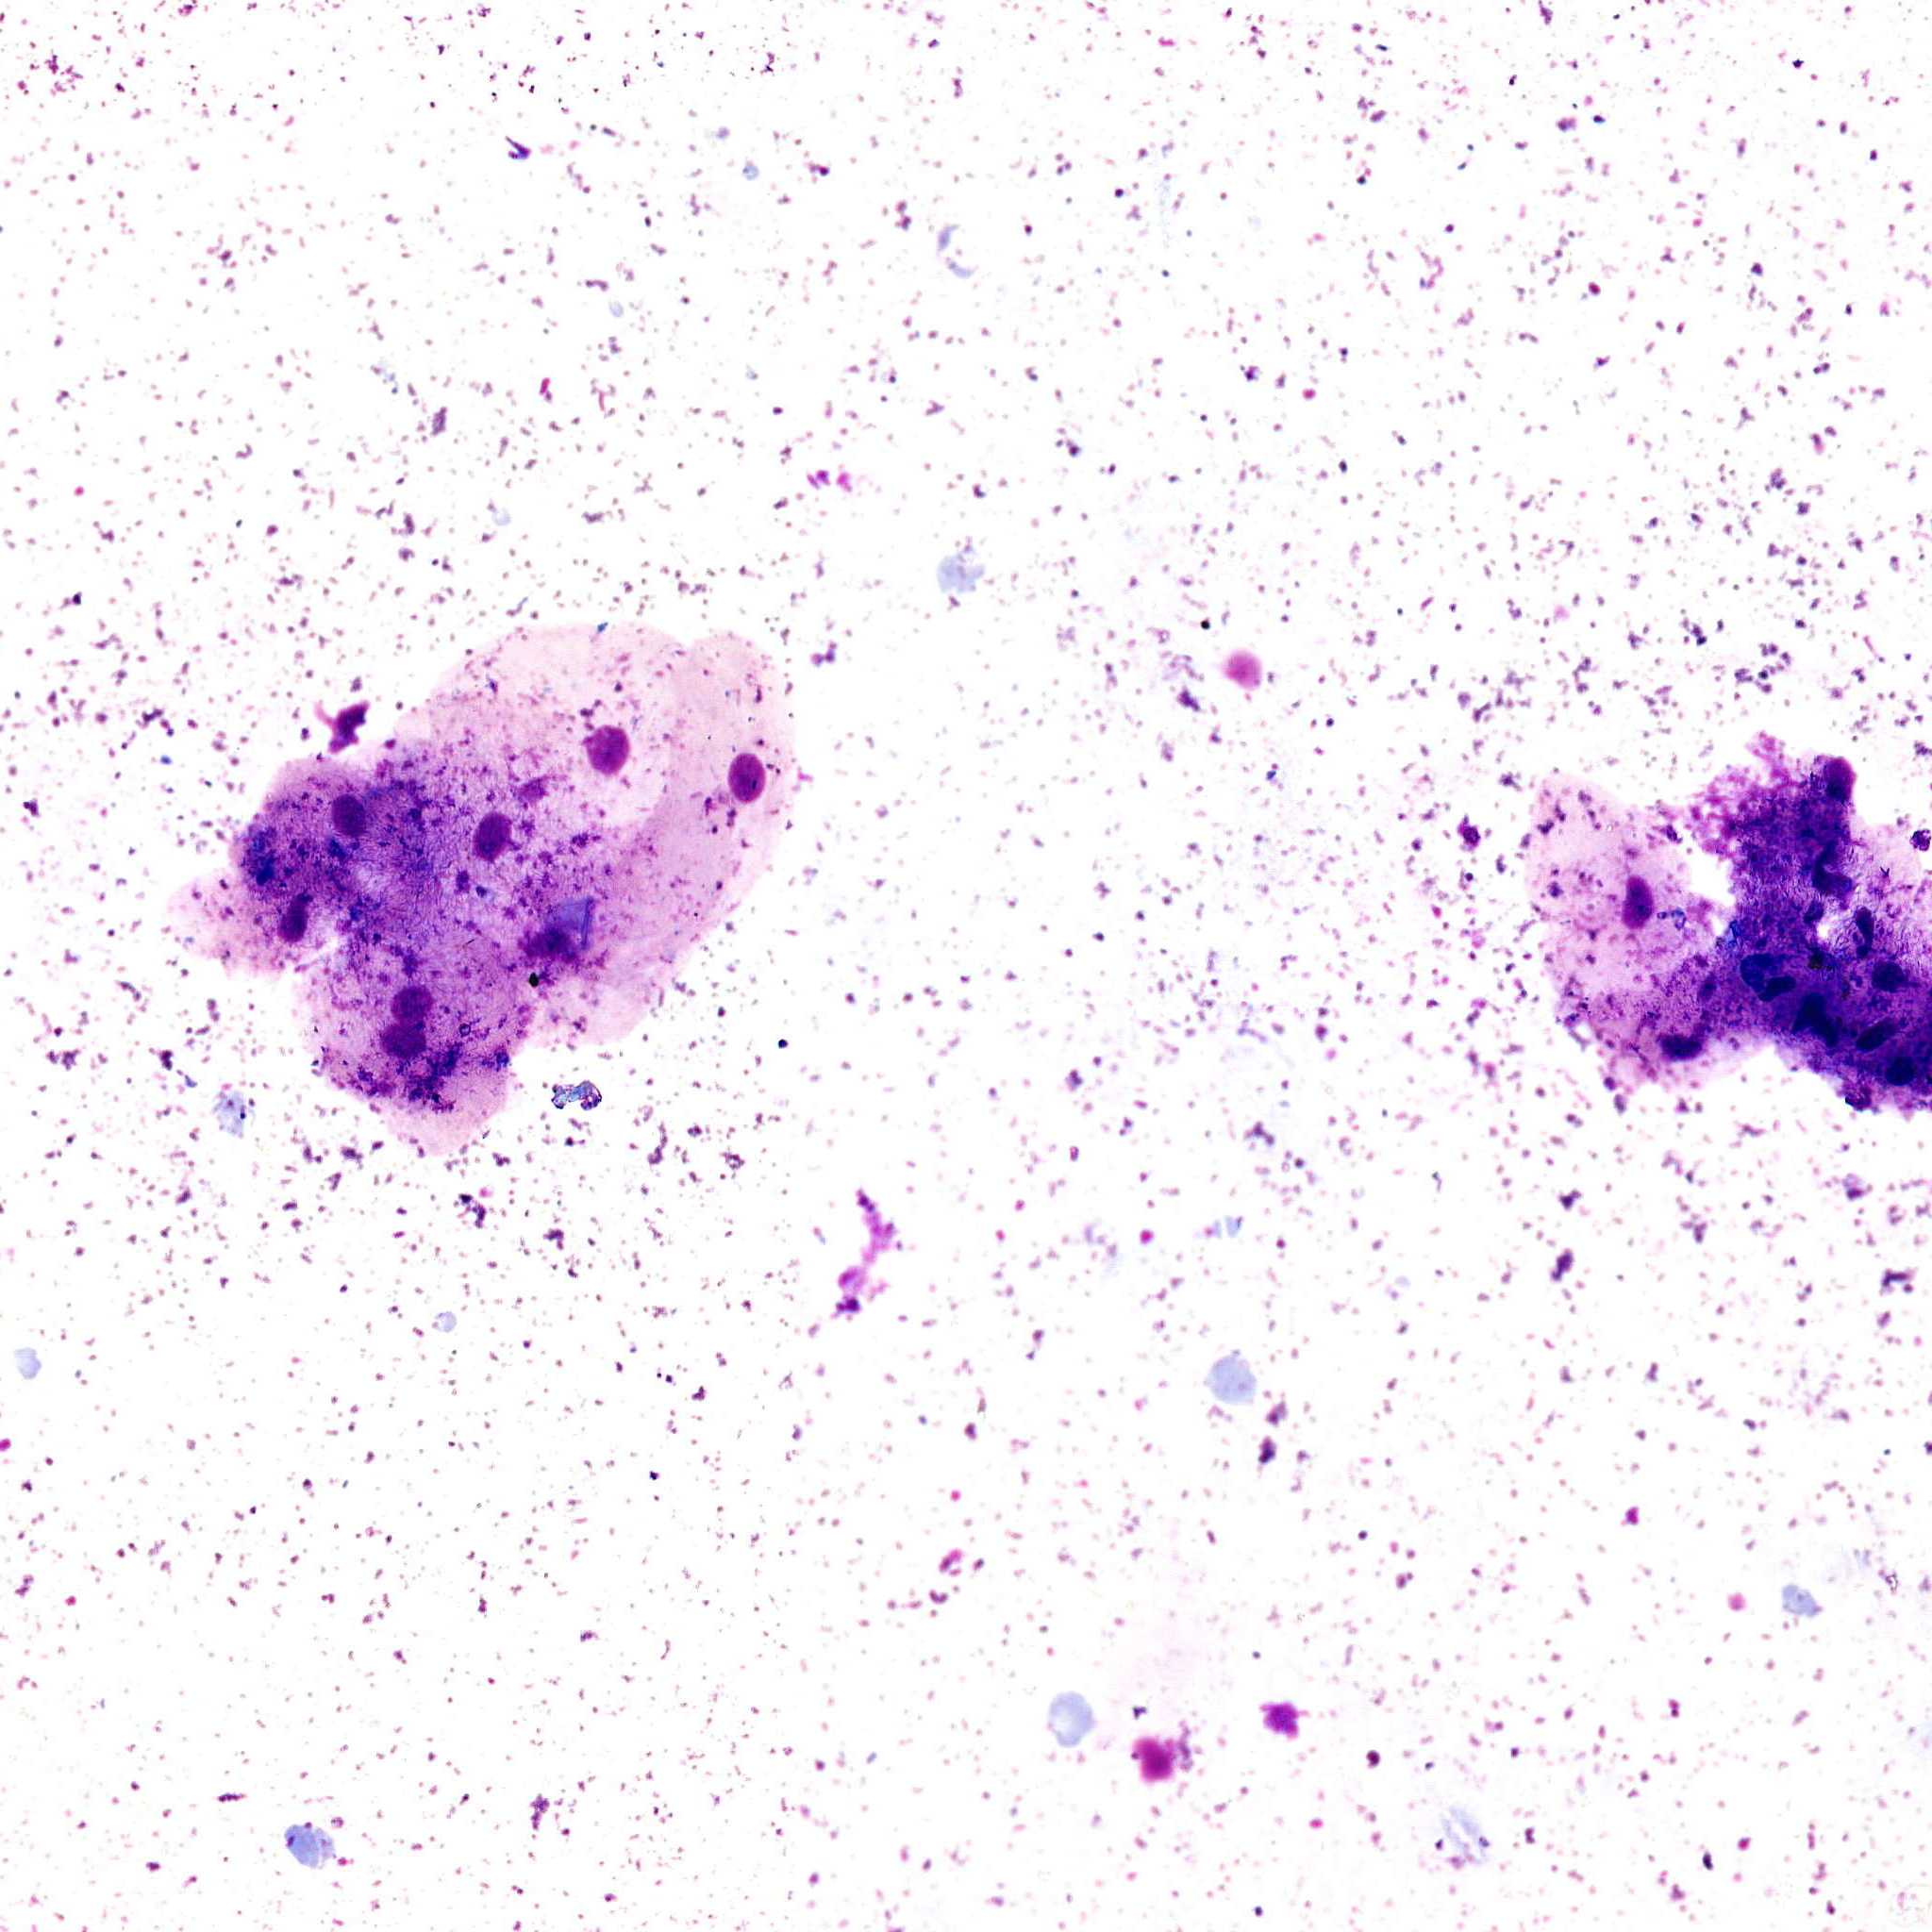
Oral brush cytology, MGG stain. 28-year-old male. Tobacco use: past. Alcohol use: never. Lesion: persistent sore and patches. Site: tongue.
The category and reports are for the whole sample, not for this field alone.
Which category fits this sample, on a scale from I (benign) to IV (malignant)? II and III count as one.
Category I: benign squamous cells without atypia.
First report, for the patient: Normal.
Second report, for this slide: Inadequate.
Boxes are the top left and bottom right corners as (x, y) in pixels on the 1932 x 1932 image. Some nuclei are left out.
Nuclei: (582, 724), (629, 774); (727, 753), (765, 802); (331, 793), (366, 838); (472, 811), (513, 862); (1620, 875), (1655, 928); (278, 895), (309, 942); (1874, 962), (1902, 989); (393, 987), (433, 1022); (383, 1023), (425, 1058); (1660, 1034), (1701, 1058); (1887, 1057), (1912, 1084)